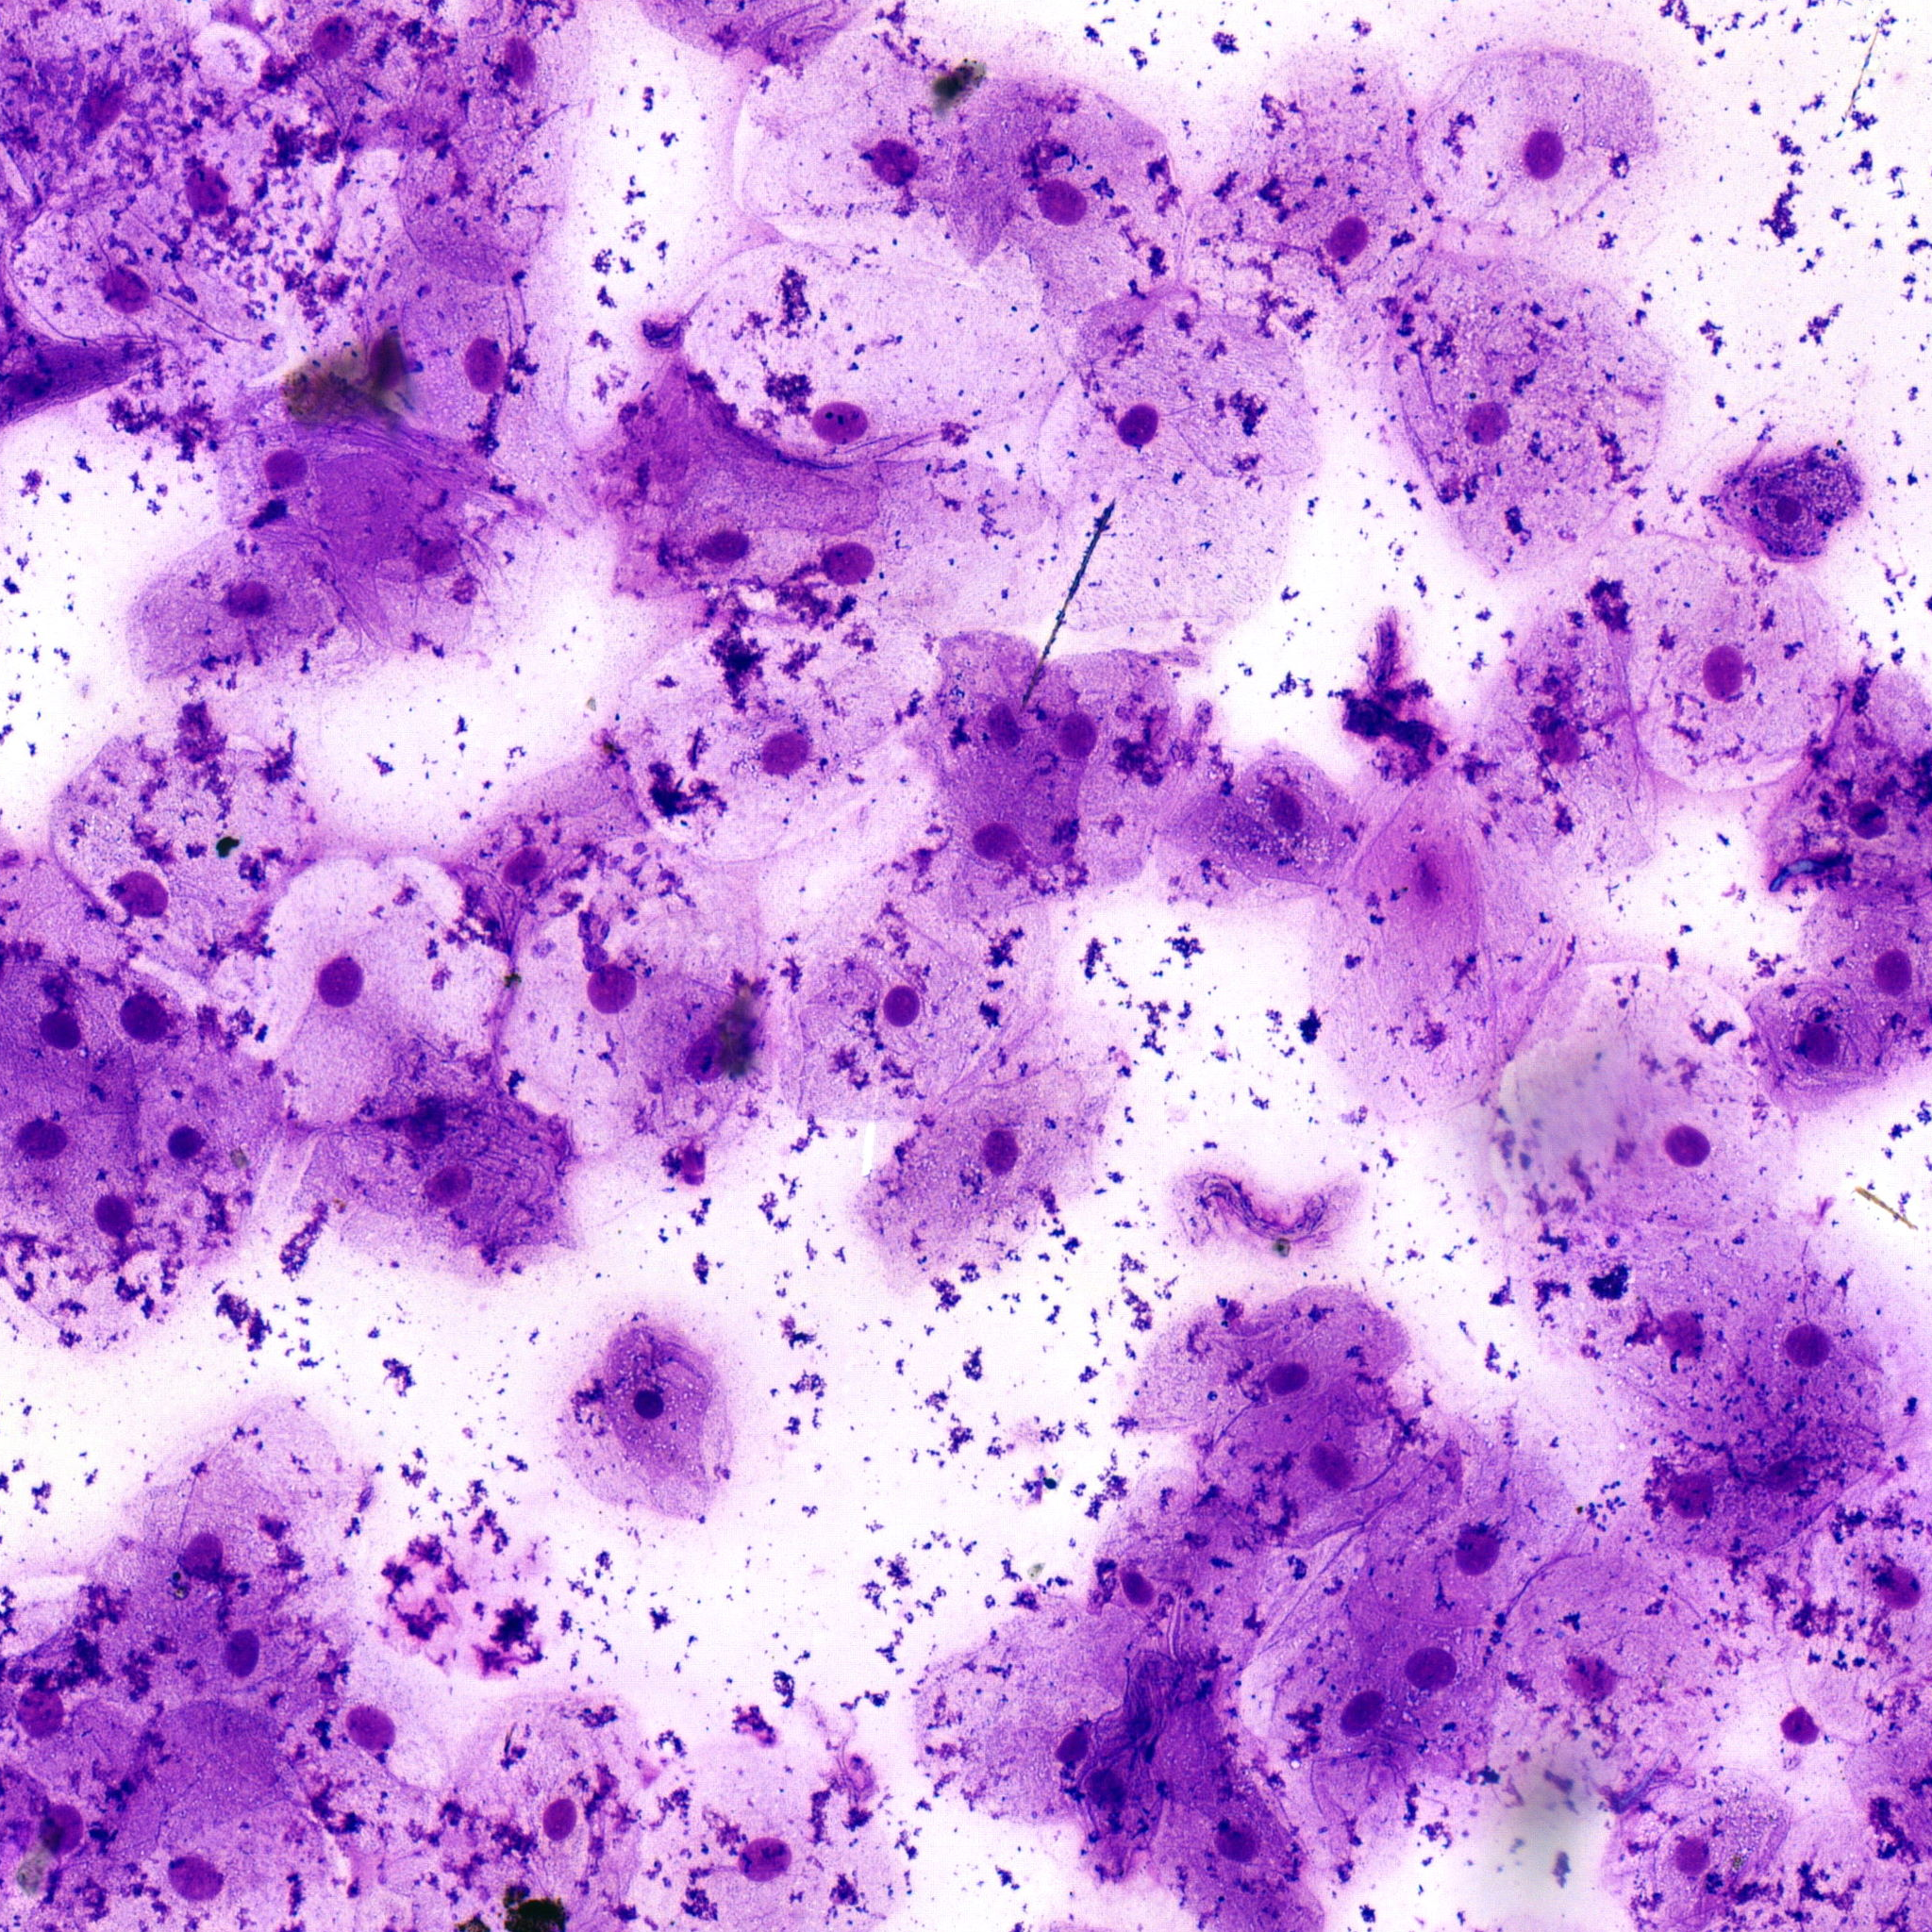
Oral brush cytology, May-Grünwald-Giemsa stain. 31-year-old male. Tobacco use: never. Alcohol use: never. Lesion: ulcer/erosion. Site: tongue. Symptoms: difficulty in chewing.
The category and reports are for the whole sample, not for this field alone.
Cytological category of the sample: I of IV, benign squamous cells without atypia.
Original report on the patient: Normal.
Later read of this slide: NILM.
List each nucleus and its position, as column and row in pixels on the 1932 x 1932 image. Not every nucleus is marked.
Nuclei: column 333, row 37; column 521, row 63; column 103, row 108; column 1542, row 154; column 889, row 163; column 206, row 190; column 1061, row 202; column 1346, row 240; column 123, row 289; column 386, row 365; column 485, row 366; column 1486, row 423; column 839, row 423; column 1136, row 425; column 285, row 469; column 1788, row 511; column 723, row 546; column 437, row 558; column 846, row 564; column 246, row 599; column 1722, row 674; column 1004, row 726; column 1074, row 731; column 1560, row 746; column 784, row 752; column 1285, row 808; column 1868, row 821; column 997, row 844; column 524, row 865; column 138, row 895; column 1893, row 973; column 339, row 981; column 610, row 987; column 900, row 1006; column 143, row 1019; column 60, row 1028; column 1817, row 1042; column 701, row 1059; column 425, row 1121; column 41, row 1139; column 186, row 1142; column 1687, row 1146; column 998, row 1149; column 448, row 1185; column 116, row 1216; column 1682, row 1335; column 1809, row 1345; column 1286, row 1378; column 648, row 1404; column 1329, row 1465; column 1787, row 1473; column 1690, row 1494; column 1476, row 1549; column 200, row 1558; column 1137, row 1587; column 1897, row 1587; column 240, row 1652; column 1430, row 1669; column 1591, row 1679; column 40, row 1712; column 1362, row 1713; column 1799, row 1726; column 369, row 1729; column 1072, row 1745; column 1106, row 1790; column 559, row 1819; column 61, row 1826; column 1238, row 1840; column 1693, row 1857; column 764, row 1859; column 195, row 1878